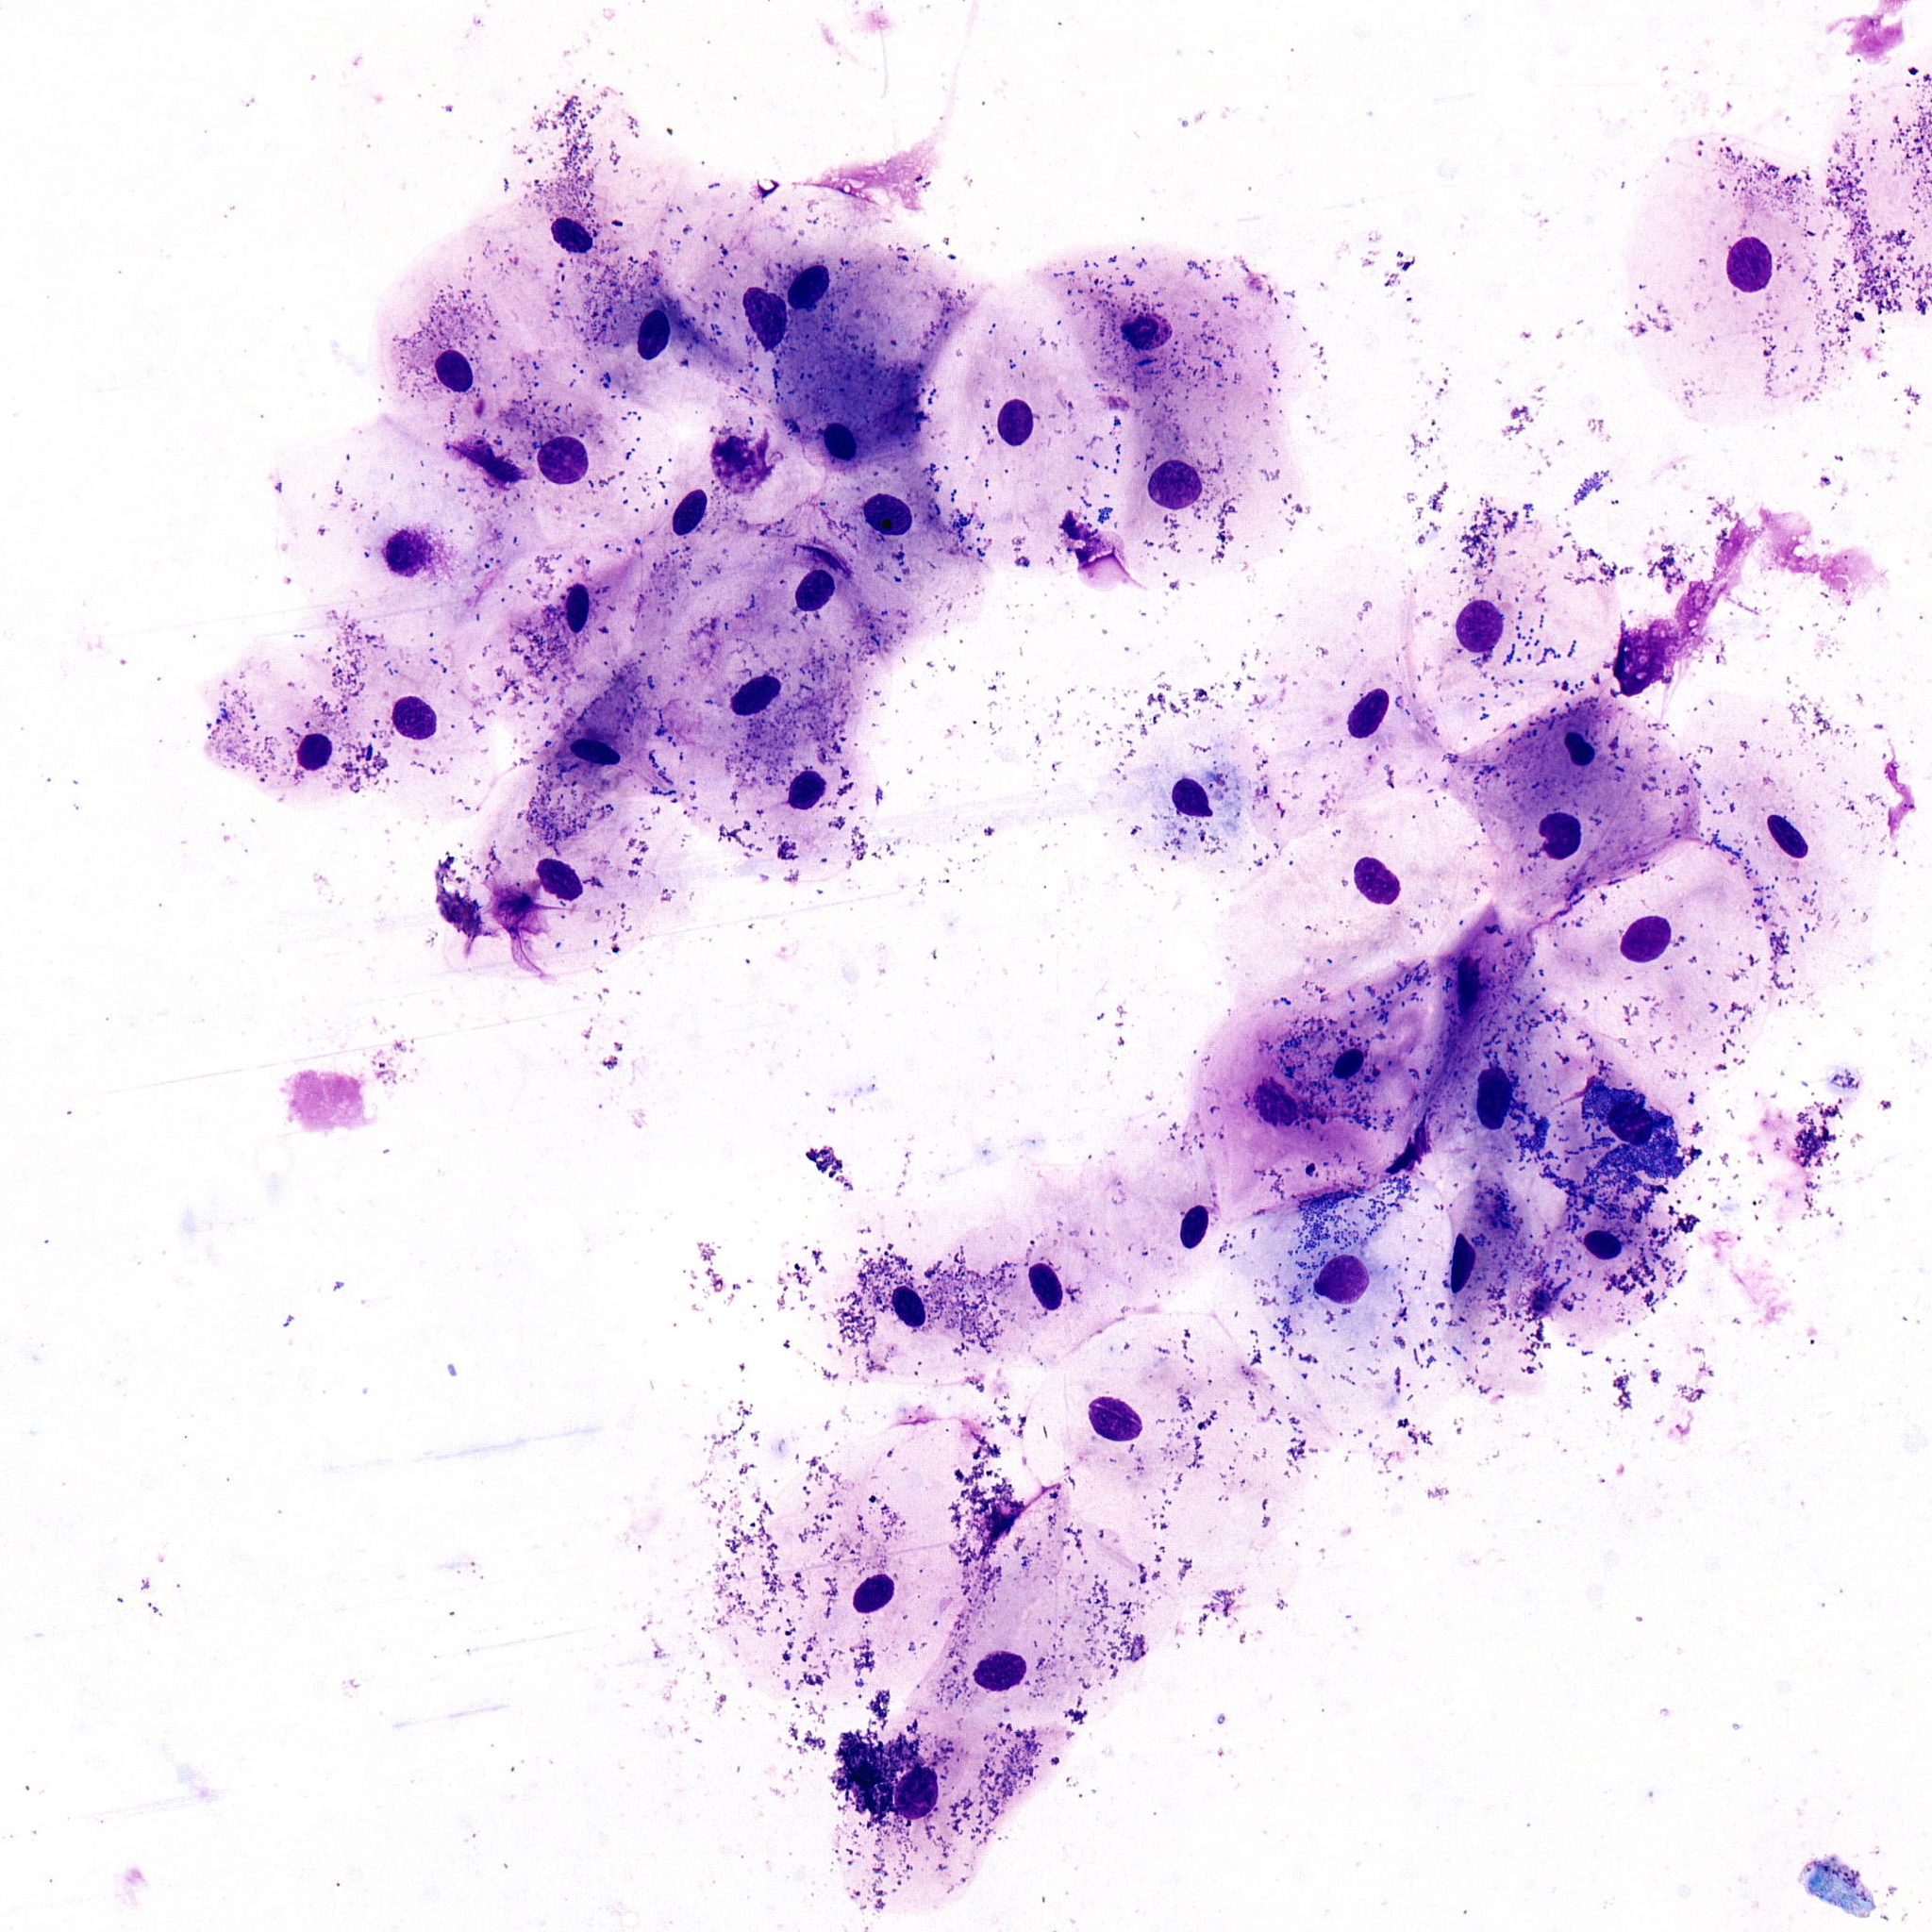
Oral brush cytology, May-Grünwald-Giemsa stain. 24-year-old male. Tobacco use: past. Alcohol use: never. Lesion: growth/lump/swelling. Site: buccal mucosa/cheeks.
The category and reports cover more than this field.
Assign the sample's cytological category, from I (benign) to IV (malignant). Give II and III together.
Category I: benign squamous cells without atypia.
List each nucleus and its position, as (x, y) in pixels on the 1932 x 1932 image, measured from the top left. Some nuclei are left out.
Nuclei: (571, 235); (1749, 263); (808, 287); (765, 318); (1145, 329); (653, 333); (453, 371); (1016, 422); (840, 441); (563, 460); (1174, 484); (690, 513); (889, 515); (815, 590); (576, 608); (1480, 626); (755, 694); (1368, 713); (414, 718); (1580, 749); (314, 751); (595, 751); (806, 789); (1193, 798); (1560, 836); (1787, 836); (560, 879); (1377, 879); (1646, 939); (1349, 1063); (1494, 1097); (1277, 1104); (1632, 1124); (1194, 1227); (1602, 1244); (1341, 1280); (1046, 1286); (908, 1307); (1116, 1419); (873, 1593); (999, 1671); (917, 1793)
First report, for the patient: Normal.
Second report, for this slide: Normal.